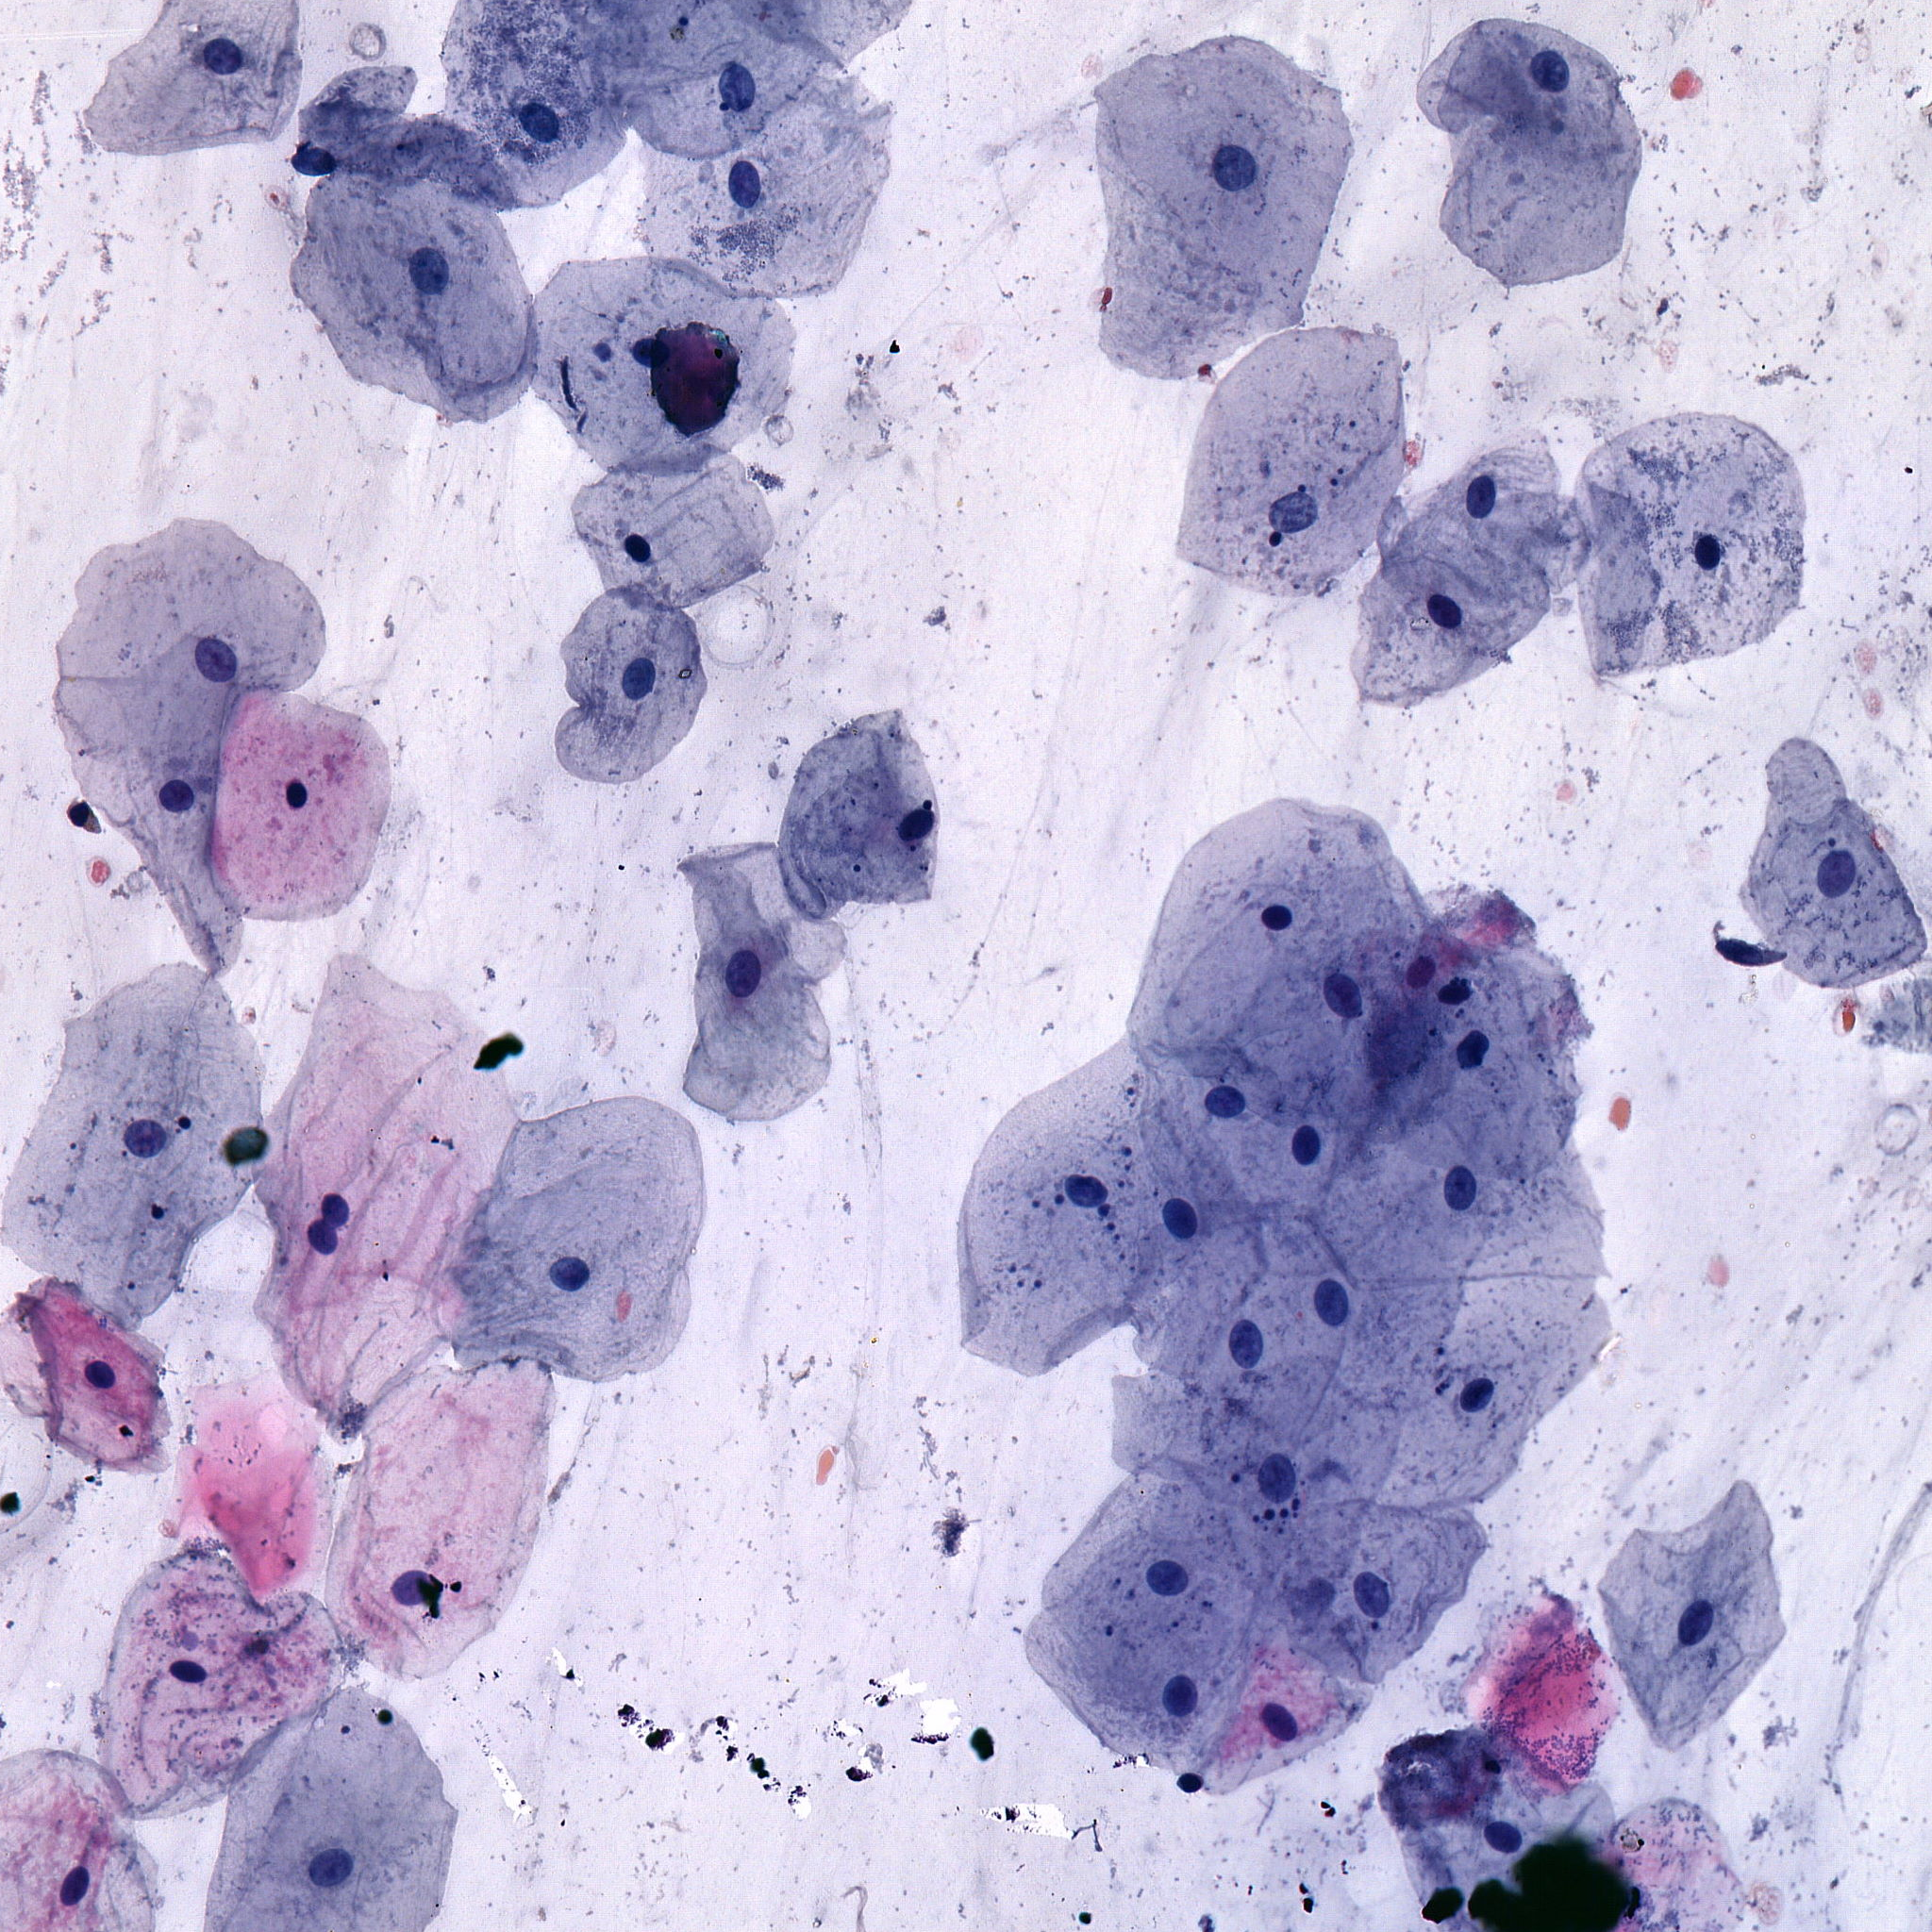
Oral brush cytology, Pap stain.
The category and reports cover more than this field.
Cytological category of the sample: I of IV, benign squamous cells without atypia.
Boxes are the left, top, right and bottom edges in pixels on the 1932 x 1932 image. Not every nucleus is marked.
Nuclei: left=202, top=37, right=244, bottom=75; left=1529, top=49, right=1570, bottom=92; left=720, top=65, right=755, bottom=109; left=519, top=103, right=558, bottom=142; left=1211, top=144, right=1257, bottom=192; left=729, top=160, right=759, bottom=207; left=411, top=248, right=449, bottom=291; left=634, top=340, right=667, bottom=367; left=1465, top=475, right=1496, bottom=518; left=1270, top=492, right=1316, bottom=532; left=625, top=536, right=649, bottom=561; left=1694, top=536, right=1722, bottom=571; left=1426, top=593, right=1462, bottom=628; left=194, top=637, right=237, bottom=682; left=621, top=658, right=656, bottom=701; left=285, top=780, right=308, bottom=808; left=157, top=778, right=194, bottom=812; left=898, top=811, right=932, bottom=841; left=1816, top=849, right=1857, bottom=897; left=1259, top=904, right=1292, bottom=930; left=1405, top=954, right=1436, bottom=989; left=724, top=949, right=763, bottom=999; left=1323, top=971, right=1362, bottom=1019; left=1456, top=1030, right=1489, bottom=1069; left=1204, top=1084, right=1245, bottom=1119; left=122, top=1120, right=166, bottom=1158; left=1291, top=1124, right=1322, bottom=1165; left=1443, top=1165, right=1477, bottom=1211; left=1064, top=1174, right=1108, bottom=1206; left=321, top=1193, right=350, bottom=1224; left=1161, top=1197, right=1198, bottom=1240; left=307, top=1219, right=338, bottom=1254; left=548, top=1256, right=591, bottom=1291; left=1313, top=1279, right=1350, bottom=1325; left=1228, top=1319, right=1264, bottom=1369; left=84, top=1359, right=115, bottom=1389; left=1457, top=1376, right=1494, bottom=1412; left=1257, top=1453, right=1295, bottom=1503; left=1145, top=1559, right=1188, bottom=1595; left=393, top=1572, right=433, bottom=1605; left=1352, top=1572, right=1391, bottom=1621; left=1677, top=1599, right=1714, bottom=1646; left=169, top=1658, right=208, bottom=1684; left=1161, top=1674, right=1197, bottom=1717; left=1259, top=1702, right=1299, bottom=1742; left=1484, top=1820, right=1523, bottom=1853; left=307, top=1847, right=354, bottom=1888; left=59, top=1864, right=91, bottom=1906
Patient's initial cytology report: Normal.
Review of this slide: NILM.